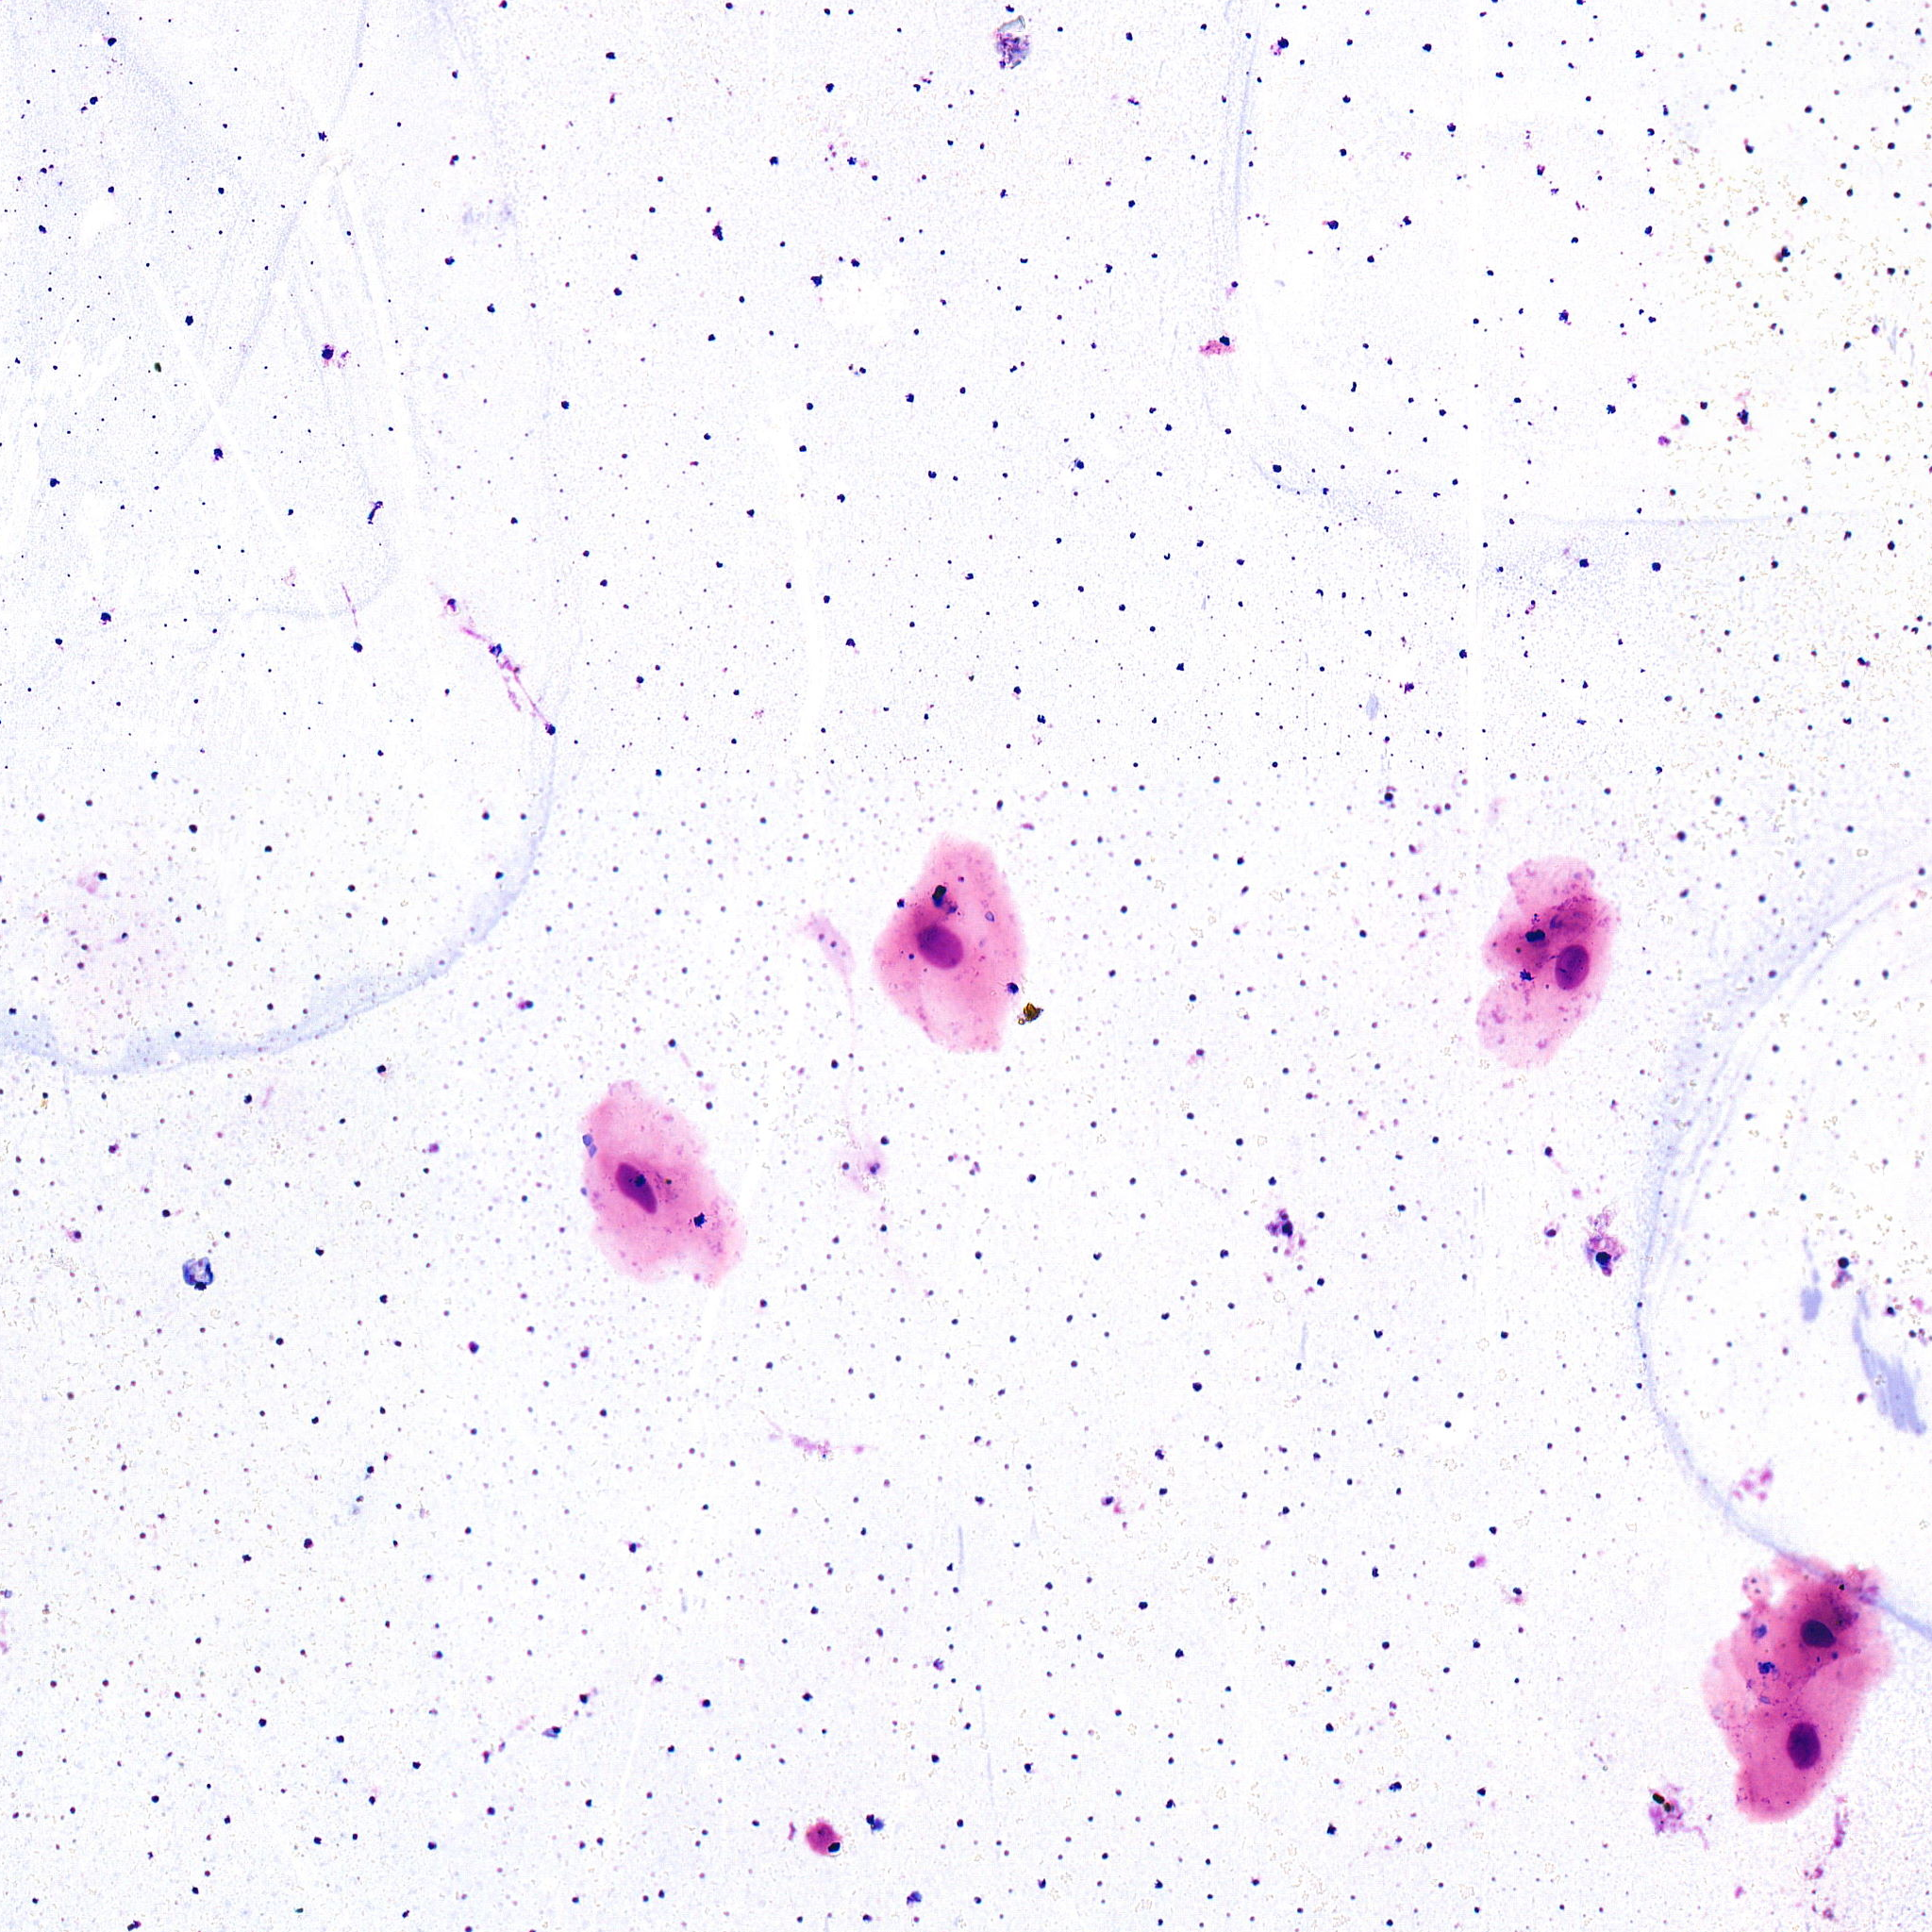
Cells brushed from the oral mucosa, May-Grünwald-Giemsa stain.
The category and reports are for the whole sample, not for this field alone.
The sample was graded category I on a scale from I to IV: normal or benign squamous epithelial cells, no cytological atypia.
First report, for the patient: Normal.
Second report, for this slide: Normal.
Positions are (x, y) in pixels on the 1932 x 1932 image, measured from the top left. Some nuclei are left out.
Nuclei: (941, 947); (1573, 967); (636, 1187); (1819, 1633); (1803, 1746)